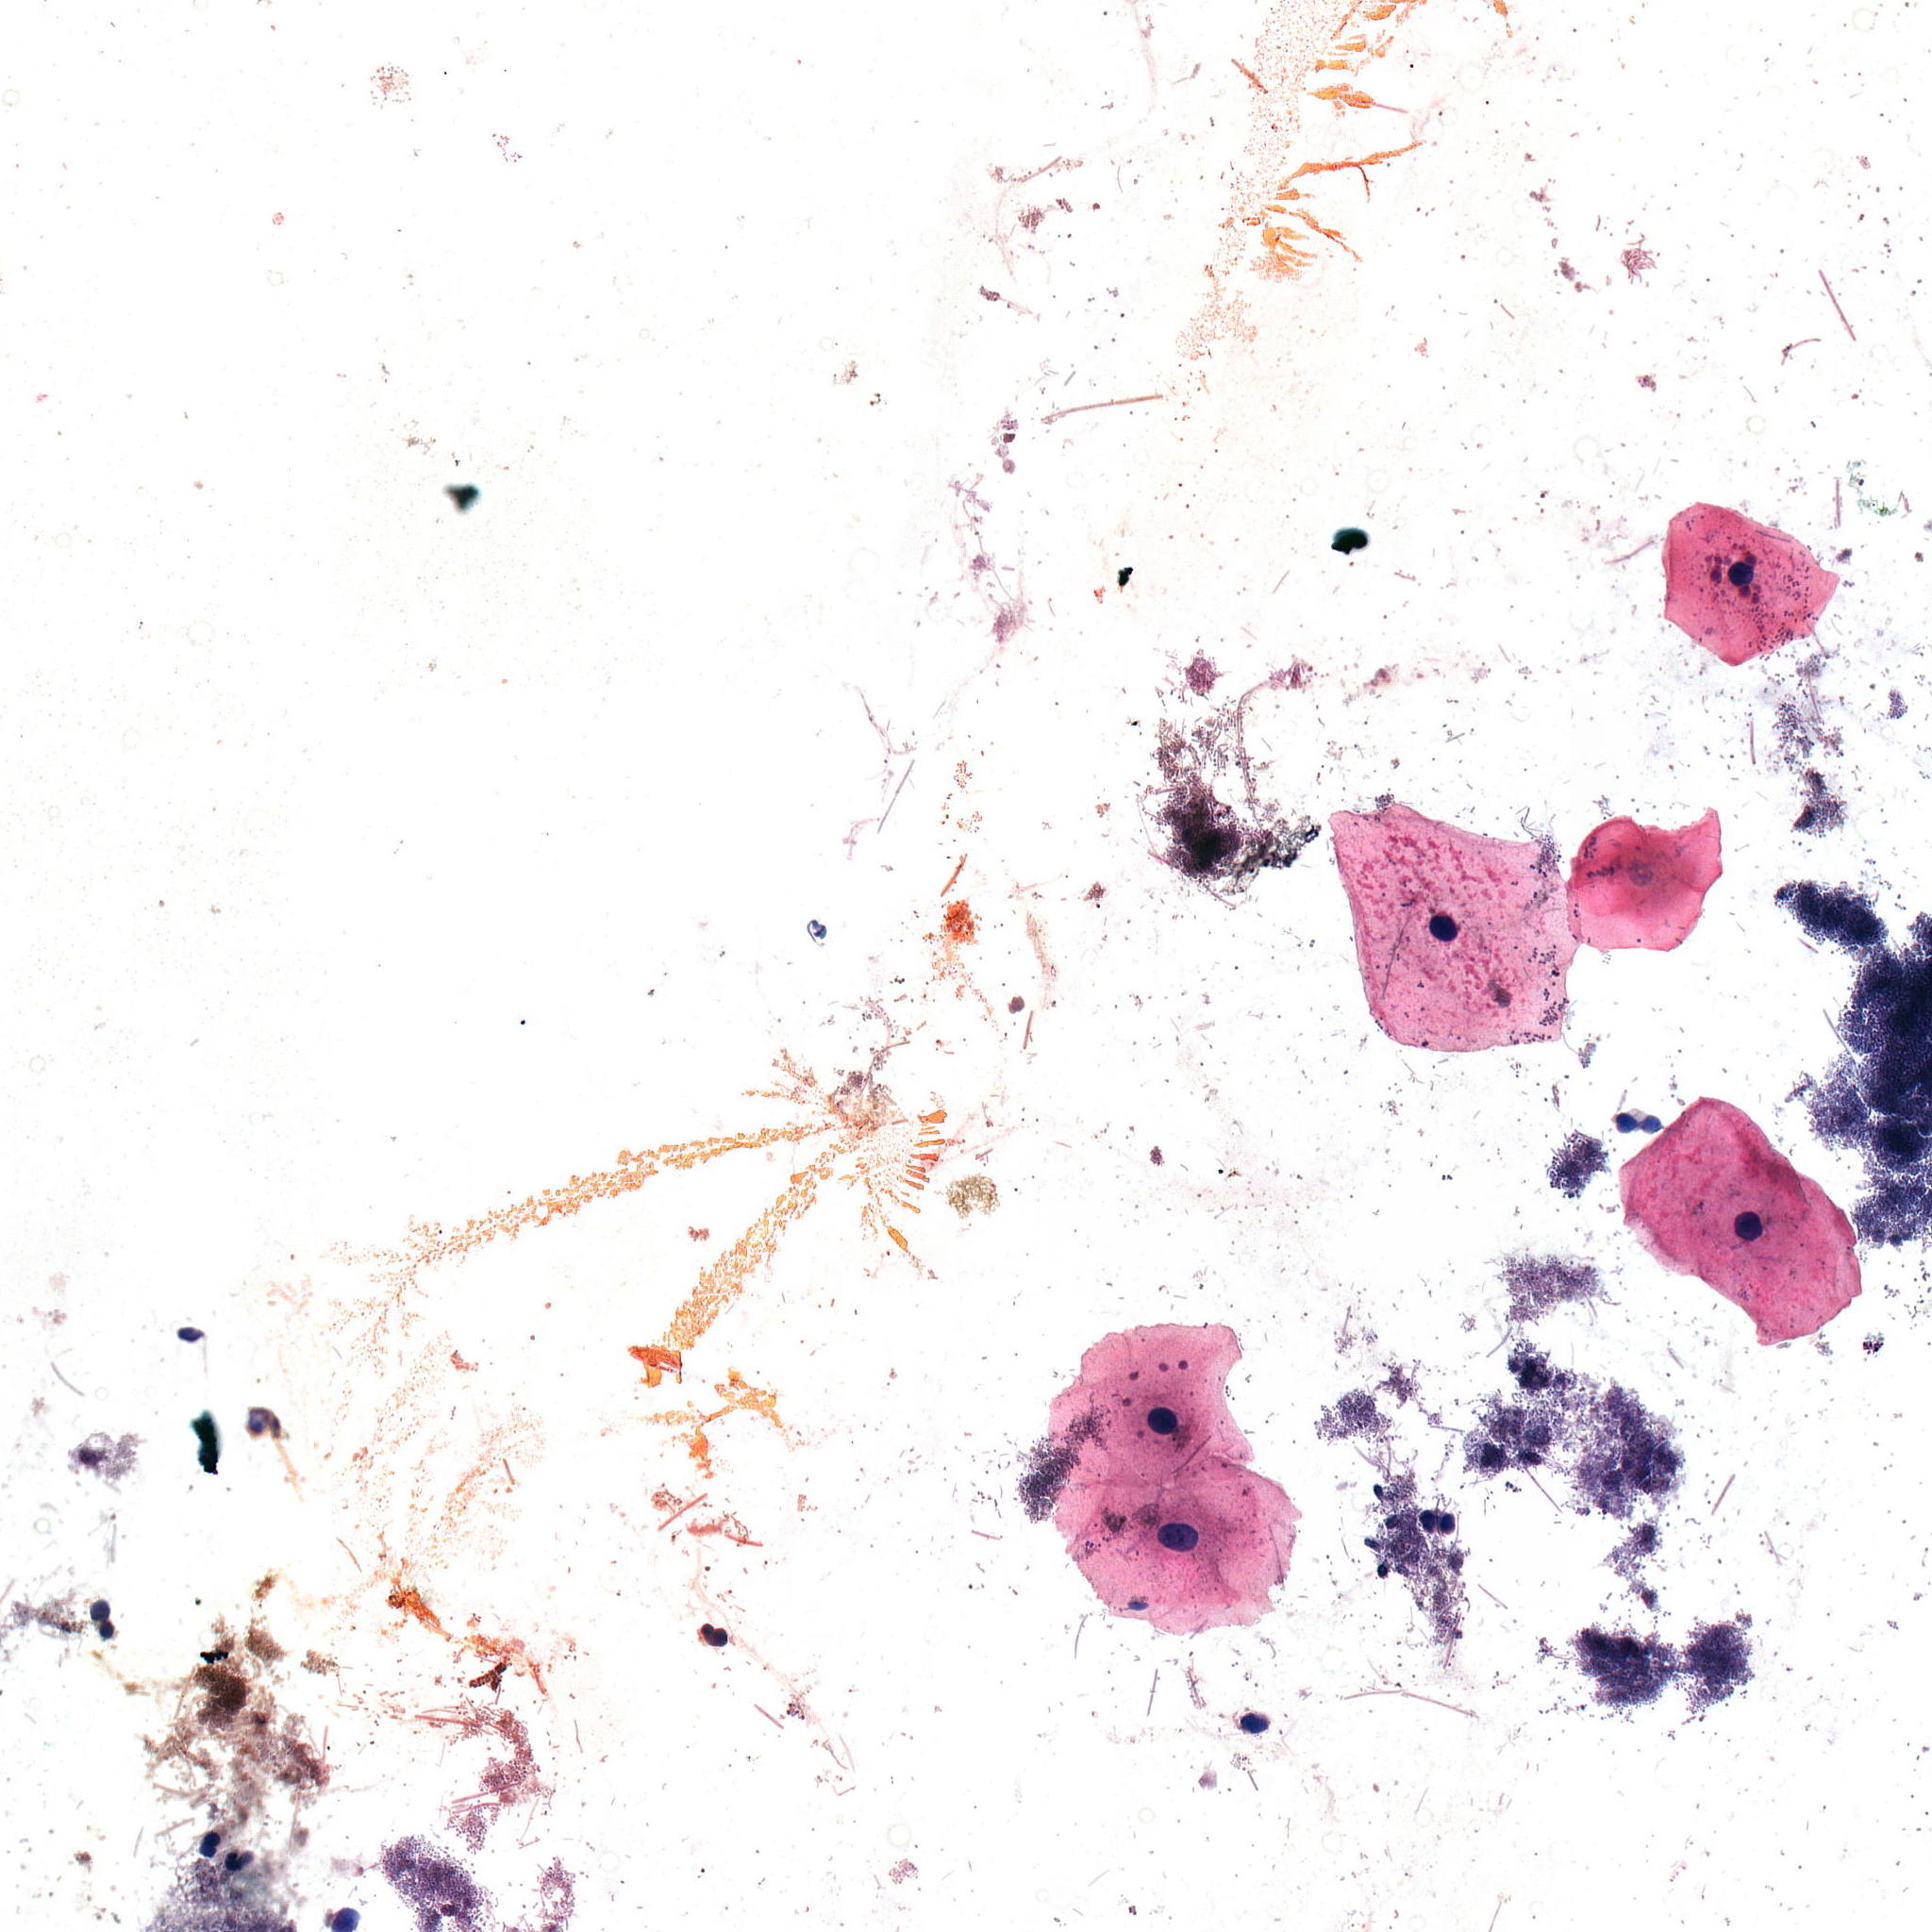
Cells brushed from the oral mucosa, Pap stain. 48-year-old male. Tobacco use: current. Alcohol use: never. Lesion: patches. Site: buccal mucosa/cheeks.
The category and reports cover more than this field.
Cytological category of the sample: I of IV, normal or benign squamous epithelial cells, no cytological atypia.
First report, for the patient: Normal.
Second report, for this slide: NILM.
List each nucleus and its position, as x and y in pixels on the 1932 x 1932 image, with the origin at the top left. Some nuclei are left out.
Nuclei: x=1741, y=575; x=1641, y=874; x=1443, y=928; x=1749, y=1226; x=1163, y=1421; x=1177, y=1537